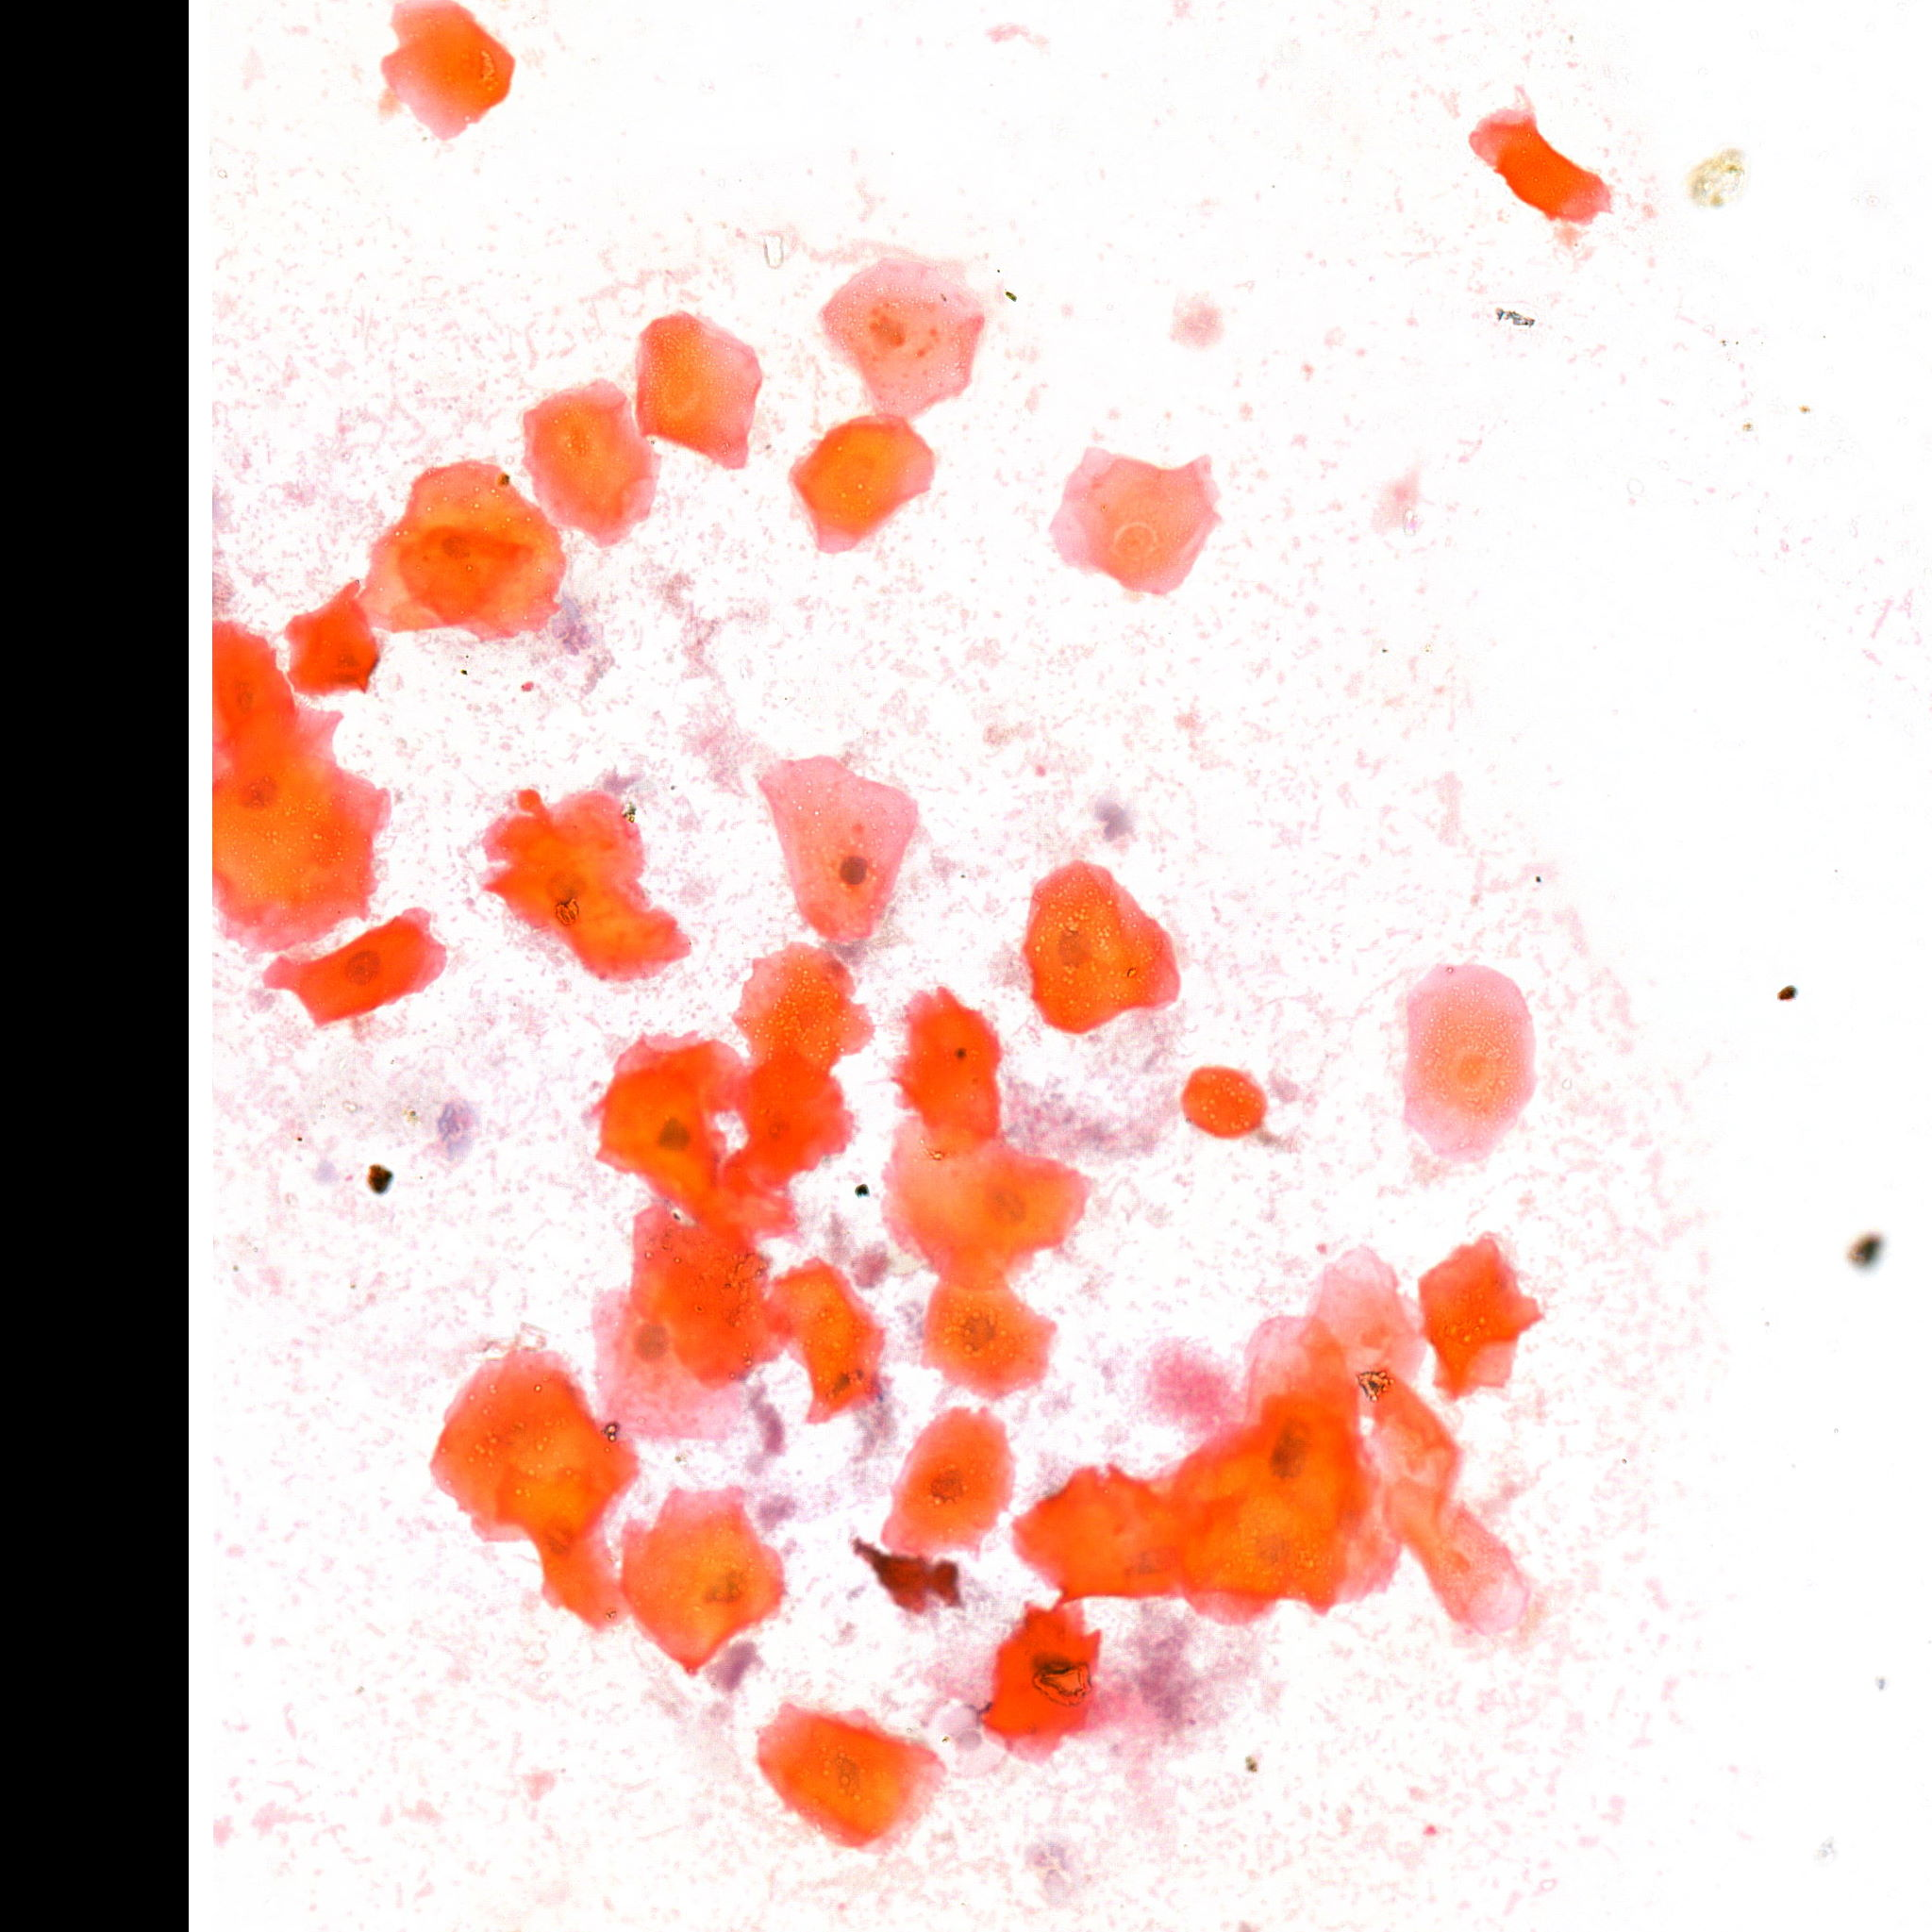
Brush smear from the mouth, Papanicolaou stain.
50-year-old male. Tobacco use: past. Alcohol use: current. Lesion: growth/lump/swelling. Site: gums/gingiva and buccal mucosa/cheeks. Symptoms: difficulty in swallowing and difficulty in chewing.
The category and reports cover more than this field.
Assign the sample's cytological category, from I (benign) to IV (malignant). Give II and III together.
Category I: normal or benign squamous epithelial cells, no cytological atypia.
Original report on the patient: Focal dense lymphocytic infiltrate with fibrosis.
Later read of this slide: Normal, uneven smear.
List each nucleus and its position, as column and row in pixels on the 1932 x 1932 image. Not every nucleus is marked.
Nuclei: column 854, row 473; column 455, row 547; column 257, row 793; column 854, row 871; column 566, row 885; column 1077, row 949; column 361, row 968; column 673, row 1135; column 1006, row 1203; column 980, row 1332; column 650, row 1342; column 1290, row 1448; column 949, row 1484; column 847, row 1774